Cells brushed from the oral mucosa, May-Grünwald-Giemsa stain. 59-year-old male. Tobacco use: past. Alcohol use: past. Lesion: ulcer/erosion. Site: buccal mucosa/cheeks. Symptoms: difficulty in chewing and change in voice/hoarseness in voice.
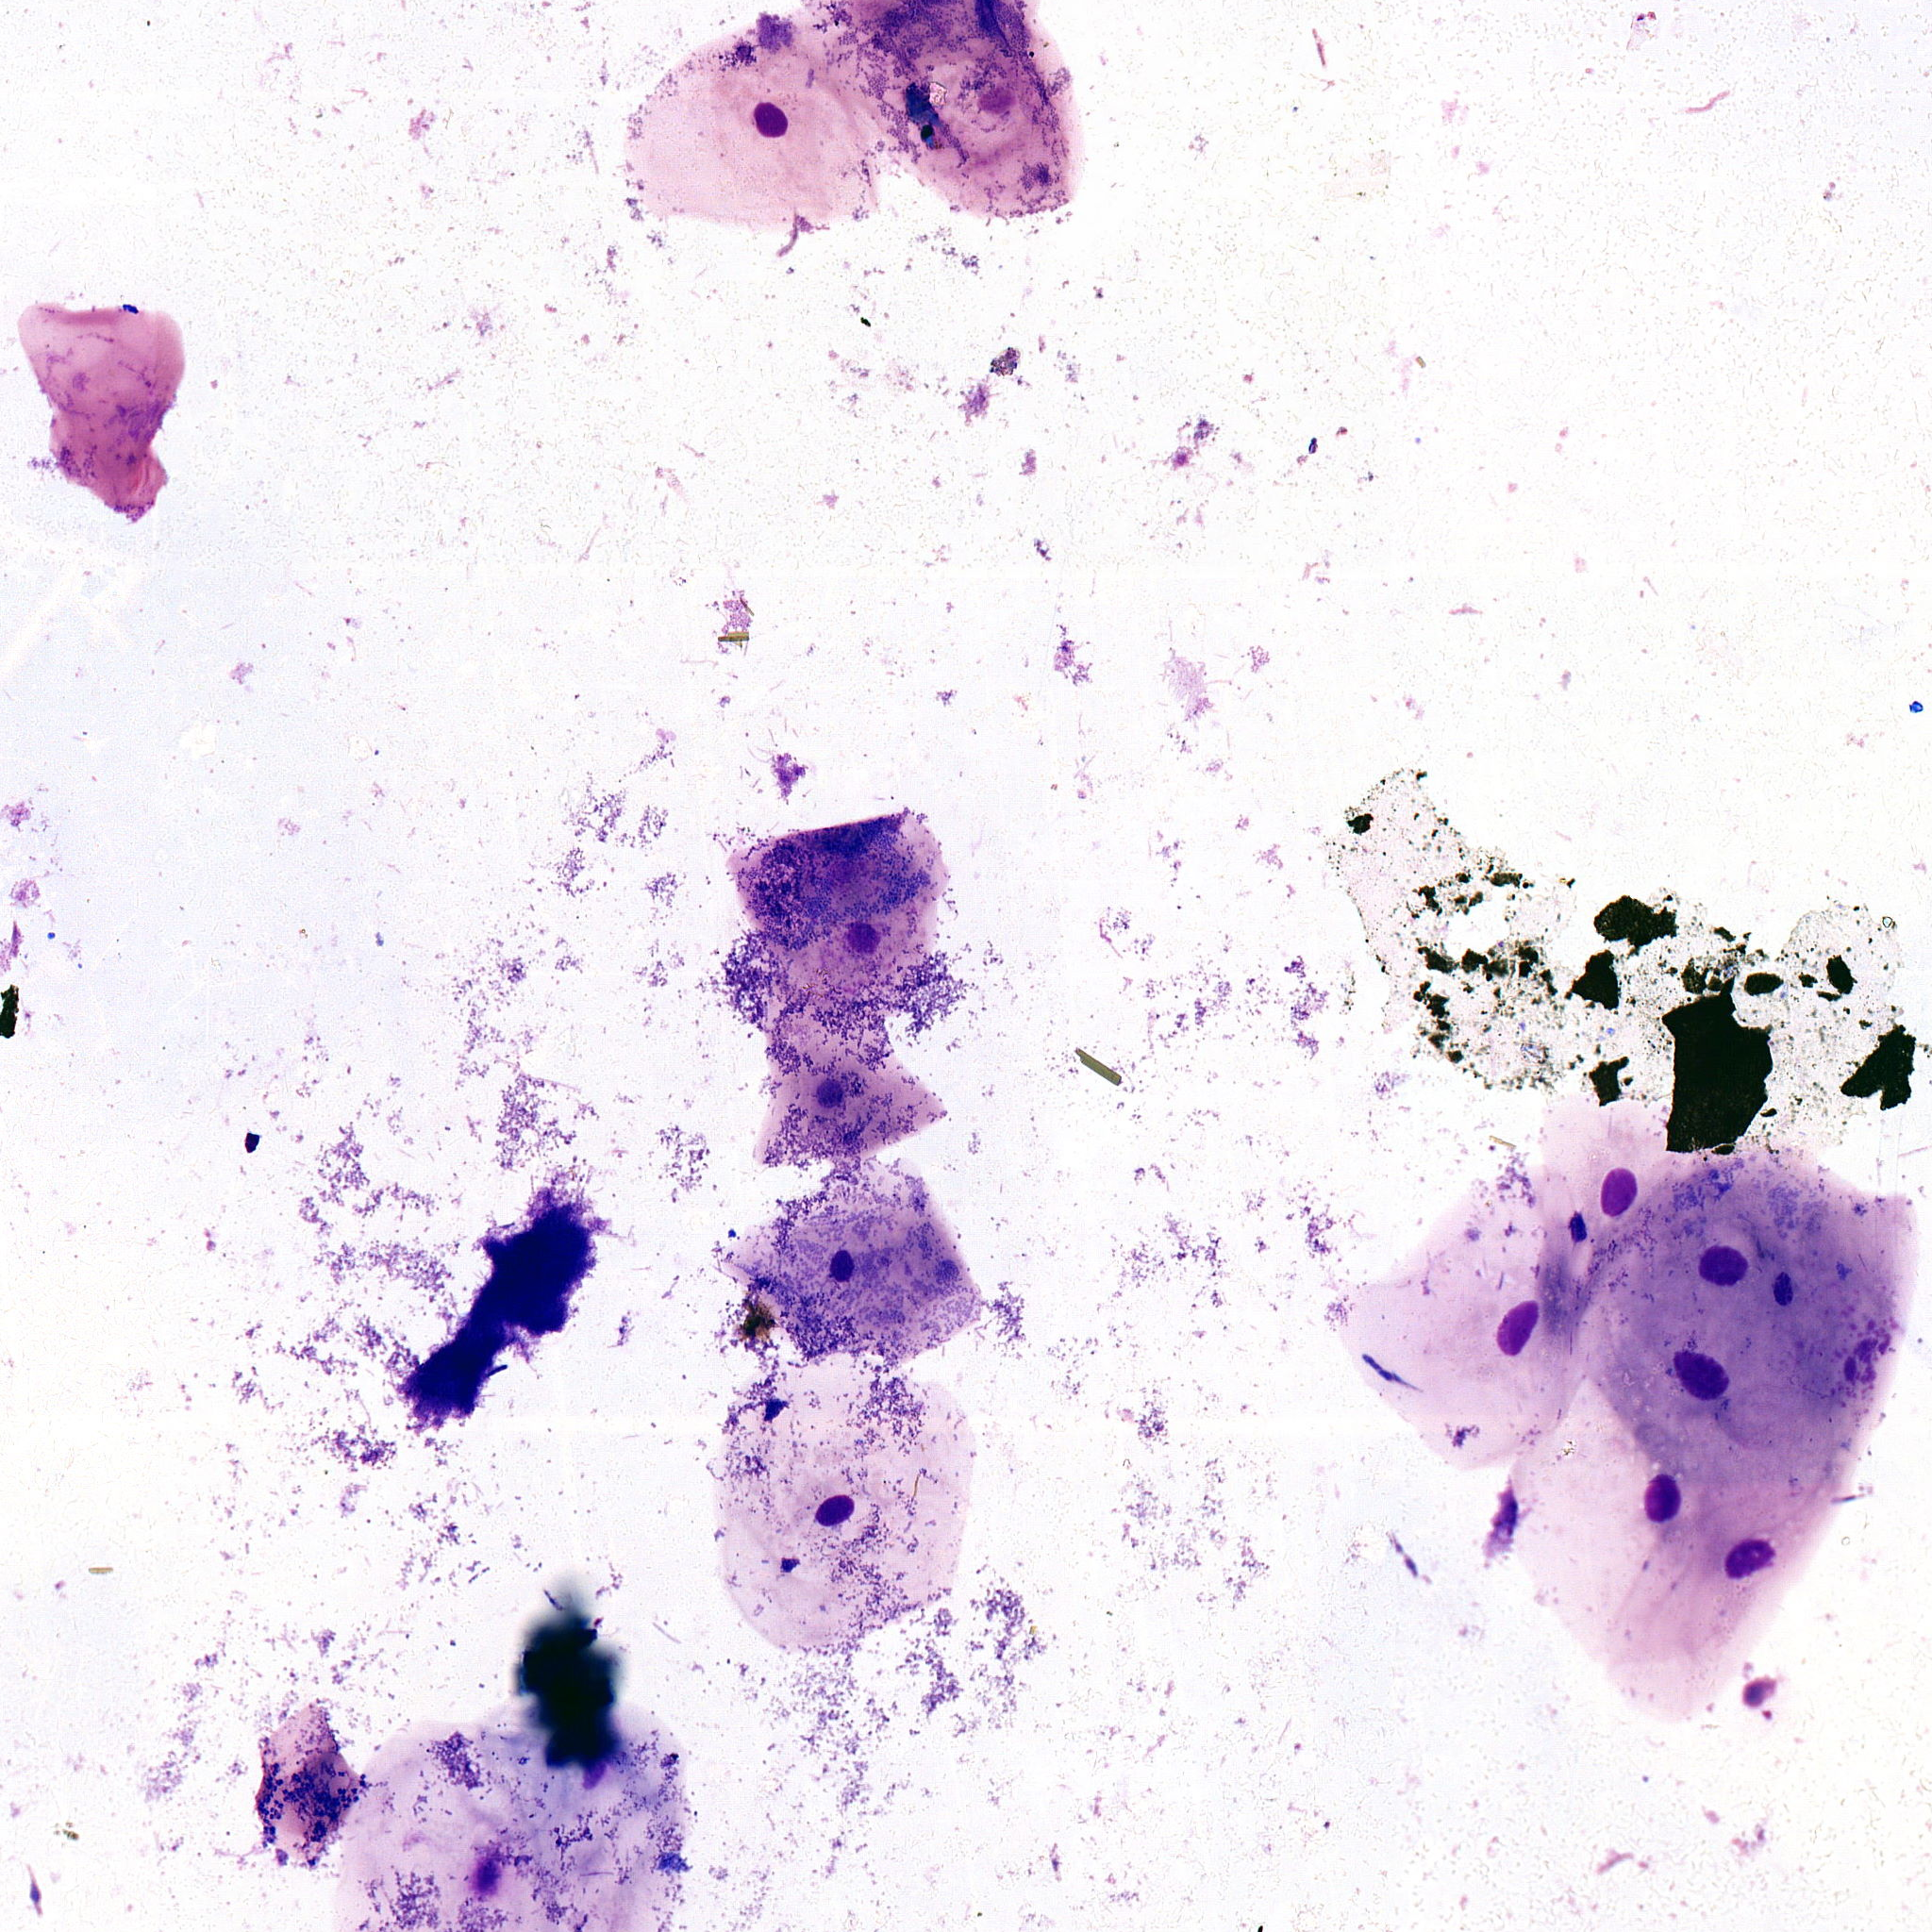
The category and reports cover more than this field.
Sample category I (scale I to IV): benign squamous cells without atypia.
Patient's initial cytology report: Normal.
Review of this slide: NILM.
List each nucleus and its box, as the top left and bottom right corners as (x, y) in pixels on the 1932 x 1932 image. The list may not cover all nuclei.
Nuclei: (978, 89), (1014, 112); (753, 102), (788, 138); (846, 922), (879, 954); (815, 1077), (845, 1108); (1600, 1168), (1638, 1216); (828, 1248), (856, 1281); (1701, 1245), (1748, 1285); (1495, 1300), (1539, 1356); (1674, 1351), (1729, 1398); (1643, 1473), (1681, 1523); (814, 1494), (854, 1526); (1724, 1538), (1775, 1578); (475, 1858), (499, 1892)